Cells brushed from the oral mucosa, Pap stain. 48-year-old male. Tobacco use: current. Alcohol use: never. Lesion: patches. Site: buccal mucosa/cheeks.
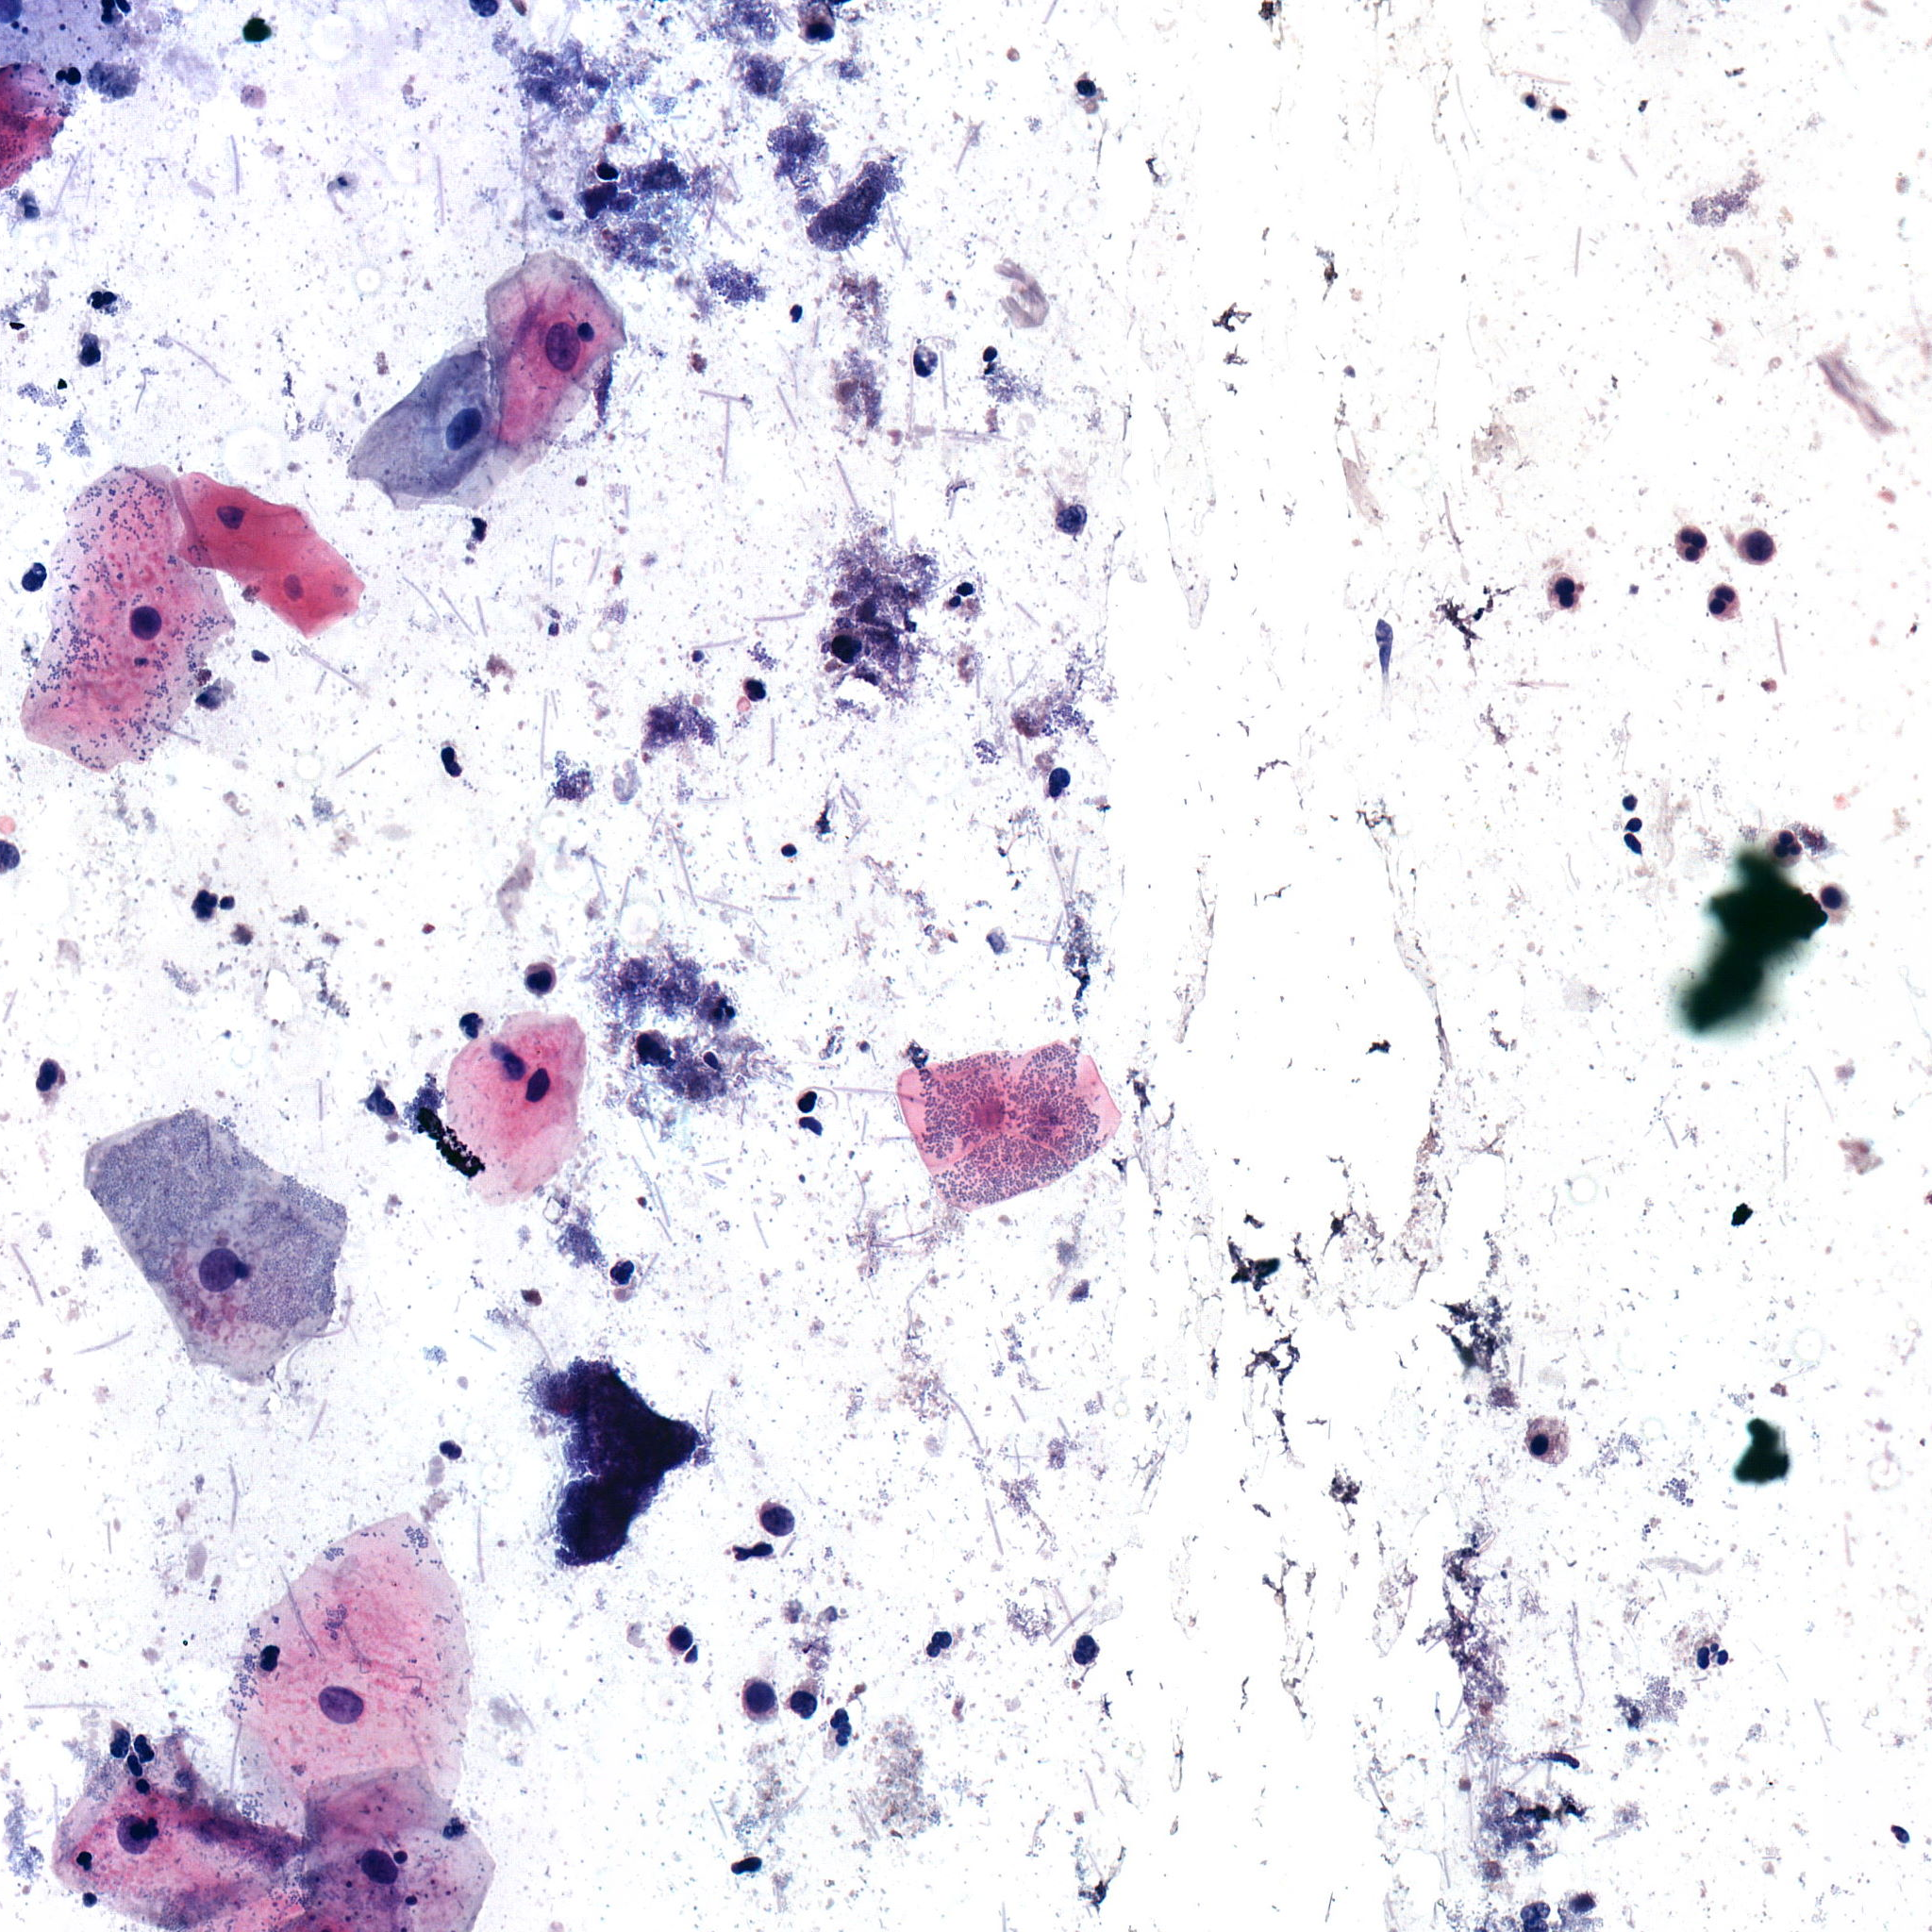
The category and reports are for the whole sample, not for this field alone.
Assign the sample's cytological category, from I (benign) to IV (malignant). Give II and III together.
Category I: benign squamous cells without atypia.
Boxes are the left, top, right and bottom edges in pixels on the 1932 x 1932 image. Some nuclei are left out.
Nuclei: left=545, top=323, right=579, bottom=371; left=448, top=408, right=480, bottom=451; left=215, top=505, right=244, bottom=530; left=284, top=574, right=304, bottom=601; left=129, top=605, right=163, bottom=640; left=526, top=1068, right=550, bottom=1103; left=974, top=1100, right=1004, bottom=1127; left=200, top=1250, right=238, bottom=1291; left=319, top=1687, right=364, bottom=1724; left=118, top=1818, right=148, bottom=1853; left=361, top=1850, right=397, bottom=1884
Patient's initial cytology report: Normal.
Review of this slide: NILM.